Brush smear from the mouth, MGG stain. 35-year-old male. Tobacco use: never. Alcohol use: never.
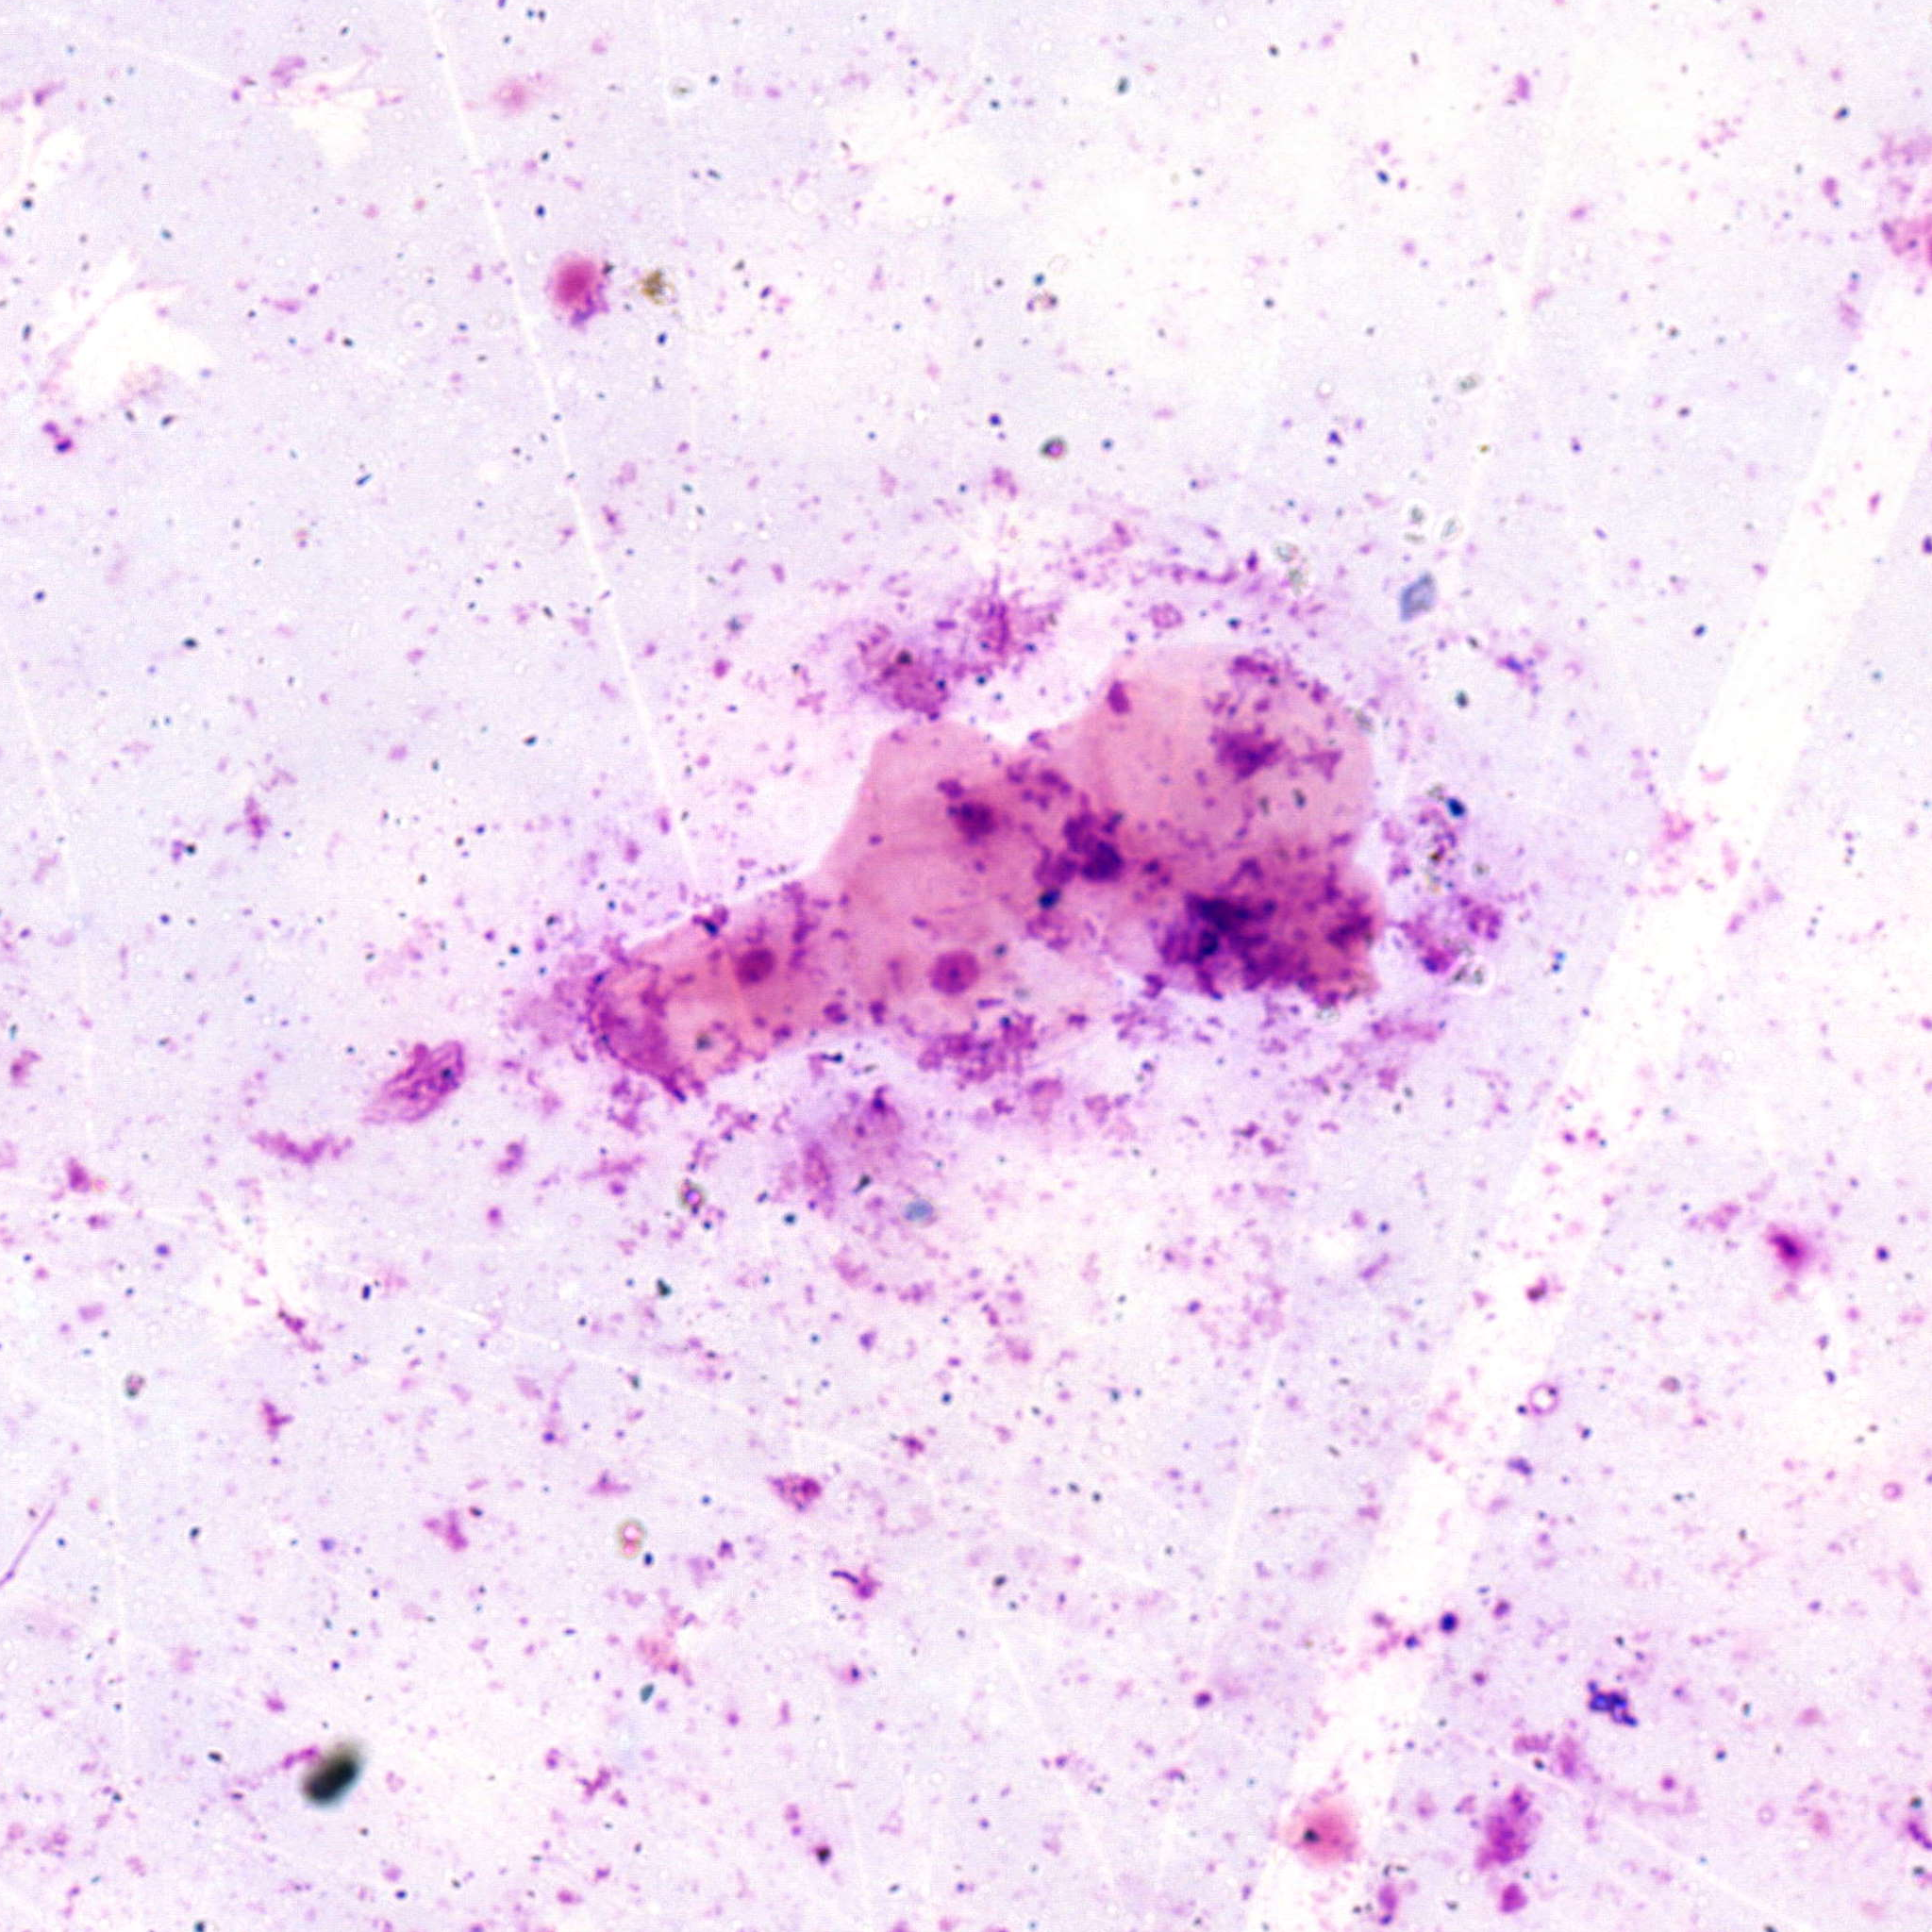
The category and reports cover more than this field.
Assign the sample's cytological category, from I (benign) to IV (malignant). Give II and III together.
Category I: benign squamous cells without atypia.
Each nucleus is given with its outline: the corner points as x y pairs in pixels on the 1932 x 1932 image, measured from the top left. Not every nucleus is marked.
Nucleus at [1220 750 1223 759 1232 765 1263 764 1274 758 1277 753 1277 745 1272 737 1264 733 1234 733 1228 736]
Nucleus at [947 811 950 827 959 835 989 836 999 825 999 817 995 810 991 807 974 799 962 799 955 802 949 806]
Nucleus at [734 956 735 979 742 986 761 982 771 974 775 967 774 953 766 946 749 945 746 950 742 950 740 954]
Nucleus at [925 972 929 987 932 990 952 996 965 992 973 988 979 979 981 970 979 960 974 953 966 949 956 949 936 955 931 959]
First report, for the patient: Normal.
Second report, for this slide: Normal.